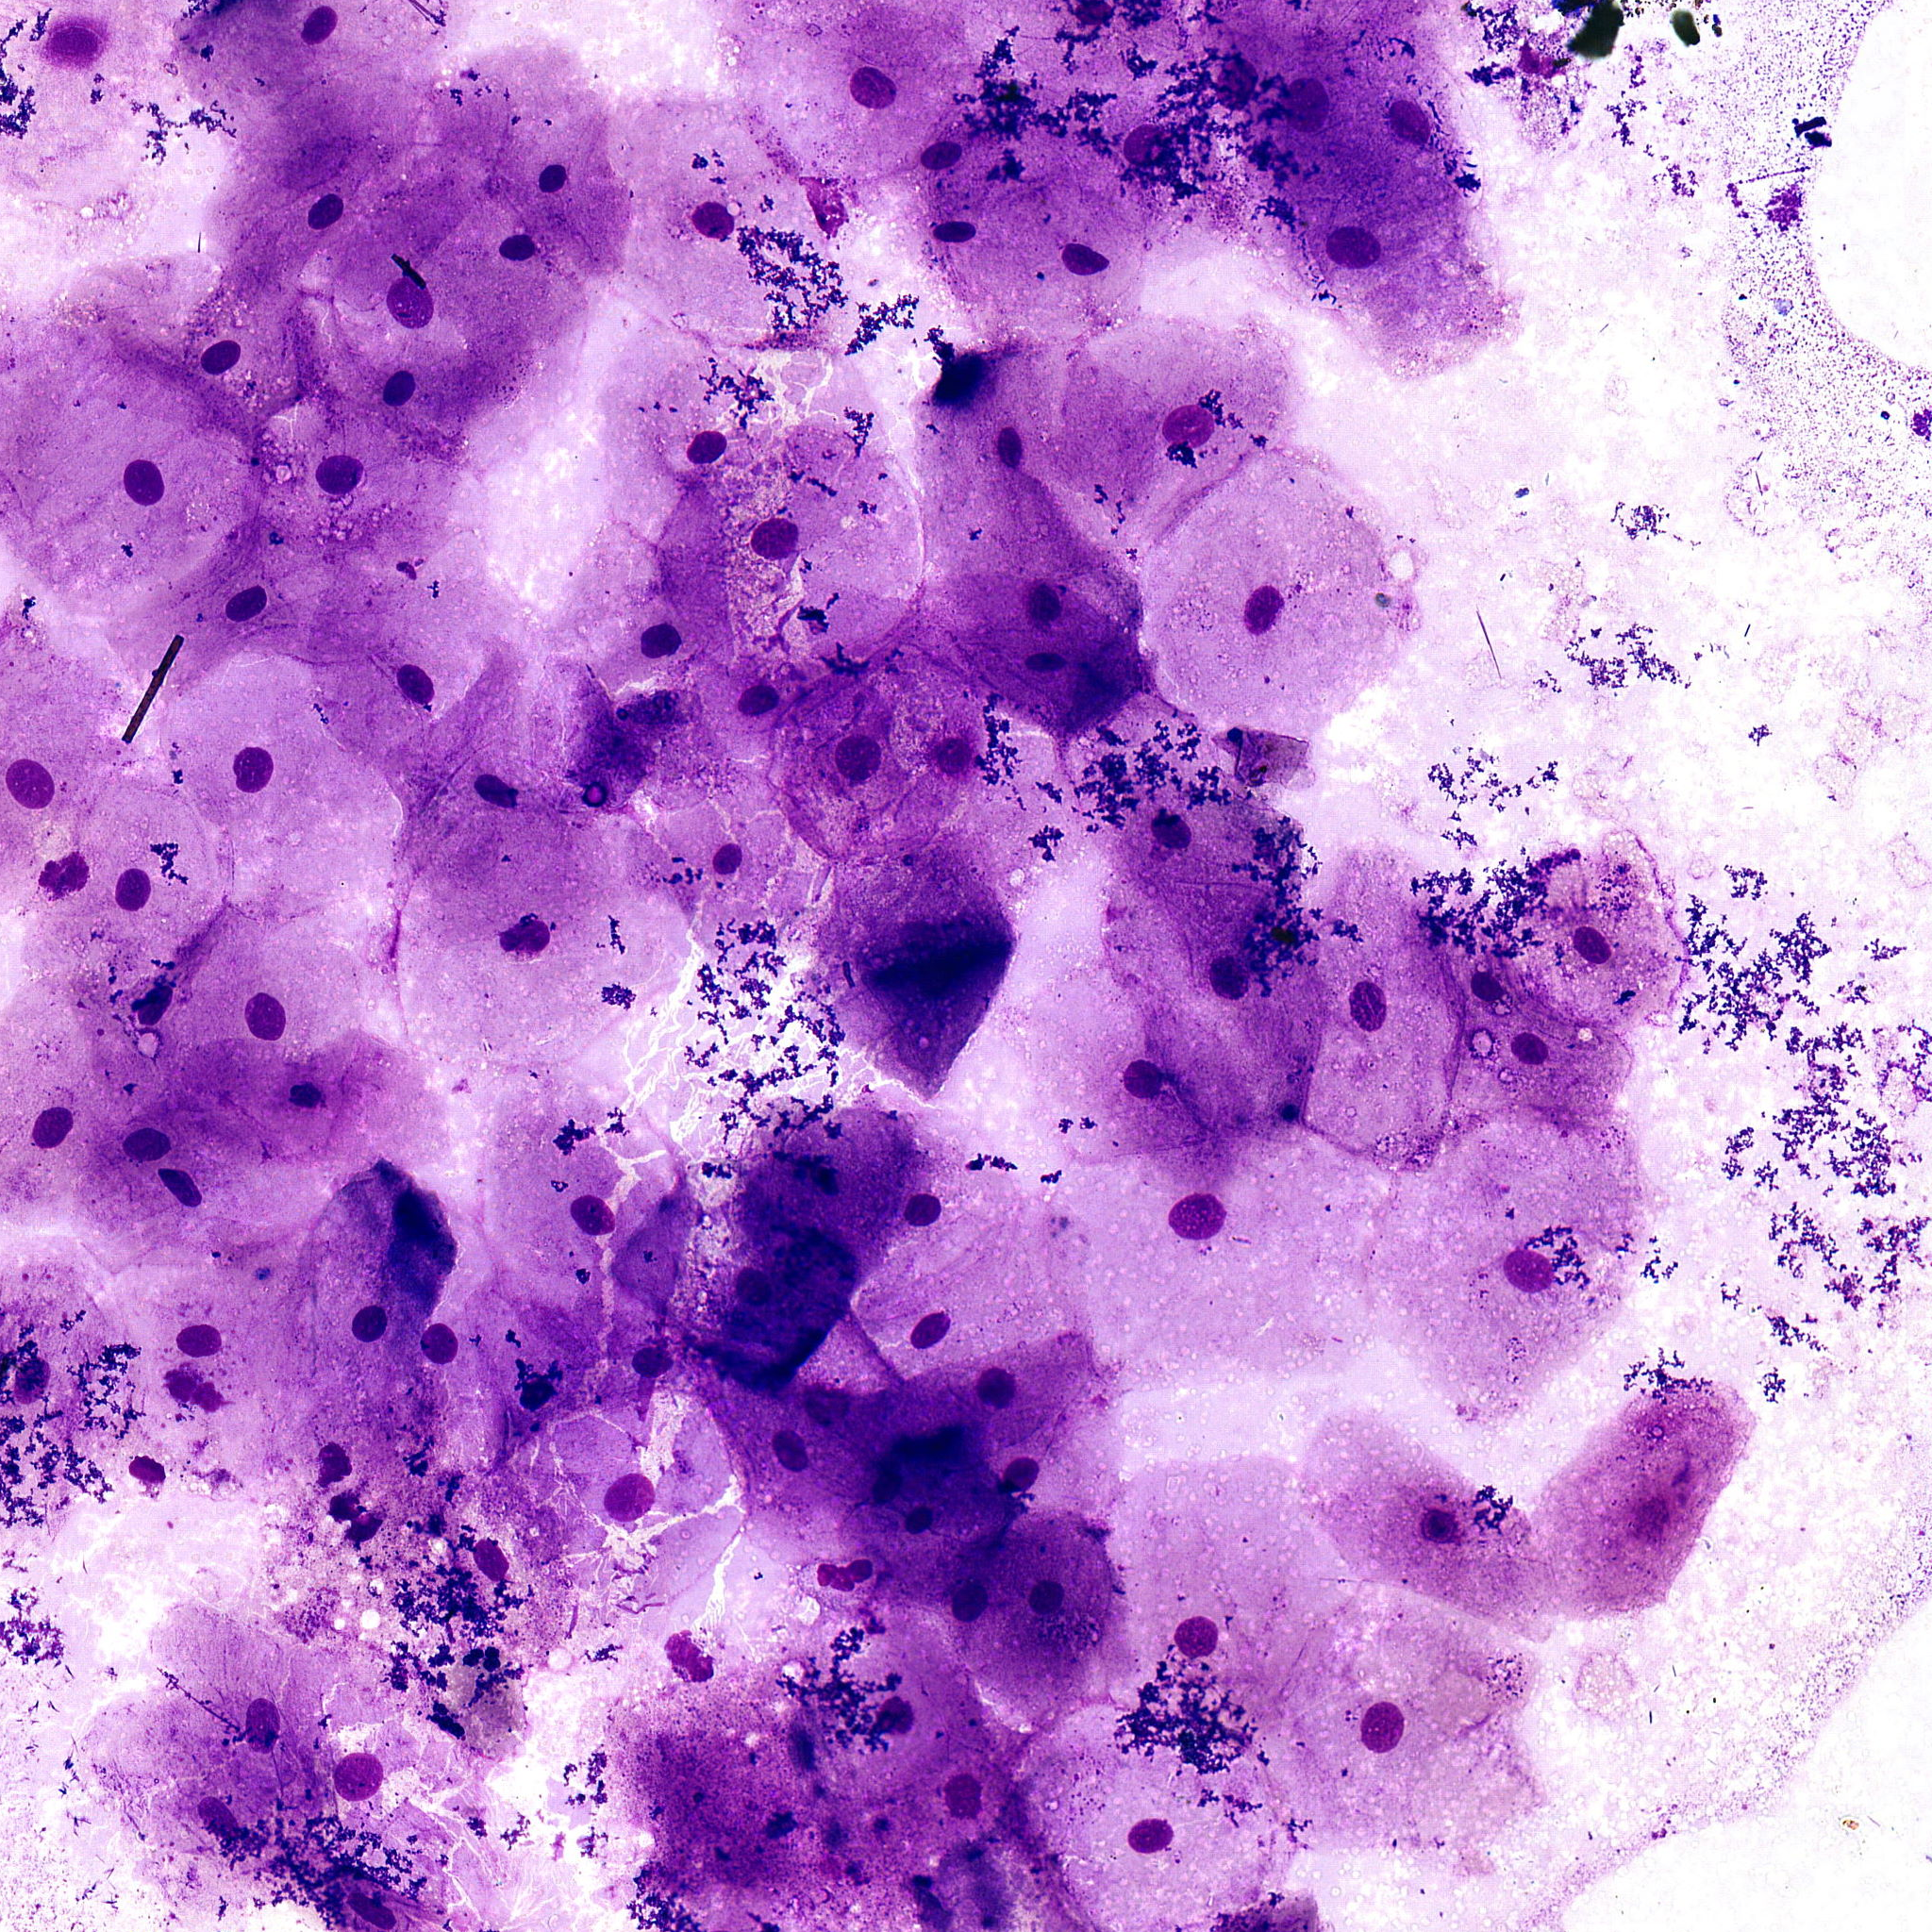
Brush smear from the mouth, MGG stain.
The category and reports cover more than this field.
Sample category I (scale I to IV): normal or benign squamous epithelial cells, no cytological atypia.
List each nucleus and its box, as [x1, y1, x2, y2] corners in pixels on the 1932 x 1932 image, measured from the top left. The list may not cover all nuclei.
Nuclei: [1075, 0, 1113, 25]; [301, 5, 339, 45]; [1215, 58, 1257, 110]; [849, 67, 897, 110]; [1284, 77, 1328, 131]; [1389, 102, 1430, 146]; [1124, 124, 1167, 164]; [920, 141, 961, 170]; [539, 165, 566, 193]; [308, 193, 345, 230]; [692, 204, 734, 238]; [933, 222, 975, 241]; [1324, 227, 1382, 269]; [497, 235, 535, 262]; [388, 276, 433, 329]; [200, 340, 241, 375]; [381, 371, 416, 408]; [1162, 406, 1214, 448]; [997, 426, 1023, 468]; [688, 430, 727, 465]; [317, 456, 363, 496]; [124, 459, 165, 507]; [752, 518, 799, 560]; [225, 584, 266, 623]; [1028, 583, 1061, 625]; [1243, 585, 1284, 635]; [641, 625, 682, 658]; [398, 664, 435, 705]; [739, 684, 780, 717]; [935, 737, 972, 776]; [837, 734, 882, 782]; [233, 746, 275, 793]; [6, 759, 56, 808]; [475, 774, 517, 808]; [1152, 814, 1193, 849]; [712, 842, 743, 875]; [115, 867, 151, 912]; [498, 921, 550, 954]; [1573, 924, 1612, 964]; [1211, 955, 1251, 999]; [1472, 972, 1505, 1000]; [1350, 981, 1387, 1033]; [245, 992, 286, 1041]; [1511, 1033, 1549, 1066]; [1124, 1060, 1163, 1100]; [289, 1082, 322, 1109]; [33, 1107, 72, 1149]; [124, 1127, 172, 1162]; [905, 1194, 941, 1227]; [570, 1194, 616, 1235]; [1169, 1193, 1228, 1241]; [1503, 1251, 1553, 1292]; [736, 1270, 770, 1304]; [352, 1306, 387, 1343]; [910, 1310, 951, 1351]; [176, 1324, 222, 1358]; [420, 1322, 460, 1366]; [630, 1348, 673, 1376]; [14, 1360, 50, 1406]; [979, 1370, 1015, 1405]; [805, 1383, 848, 1421]; [771, 1431, 808, 1471]; [1006, 1460, 1038, 1491]; [604, 1474, 654, 1519]; [907, 1507, 932, 1533]; [1421, 1510, 1460, 1543]; [475, 1541, 508, 1581]; [1031, 1584, 1063, 1613]; [953, 1586, 989, 1623]; [1174, 1616, 1218, 1658]; [245, 1699, 280, 1754]; [1359, 1701, 1405, 1754]; [334, 1753, 382, 1801]; [946, 1775, 982, 1818]; [1127, 1818, 1174, 1854]
Patient's initial cytology report: Normal.
Review of this slide: NILM.